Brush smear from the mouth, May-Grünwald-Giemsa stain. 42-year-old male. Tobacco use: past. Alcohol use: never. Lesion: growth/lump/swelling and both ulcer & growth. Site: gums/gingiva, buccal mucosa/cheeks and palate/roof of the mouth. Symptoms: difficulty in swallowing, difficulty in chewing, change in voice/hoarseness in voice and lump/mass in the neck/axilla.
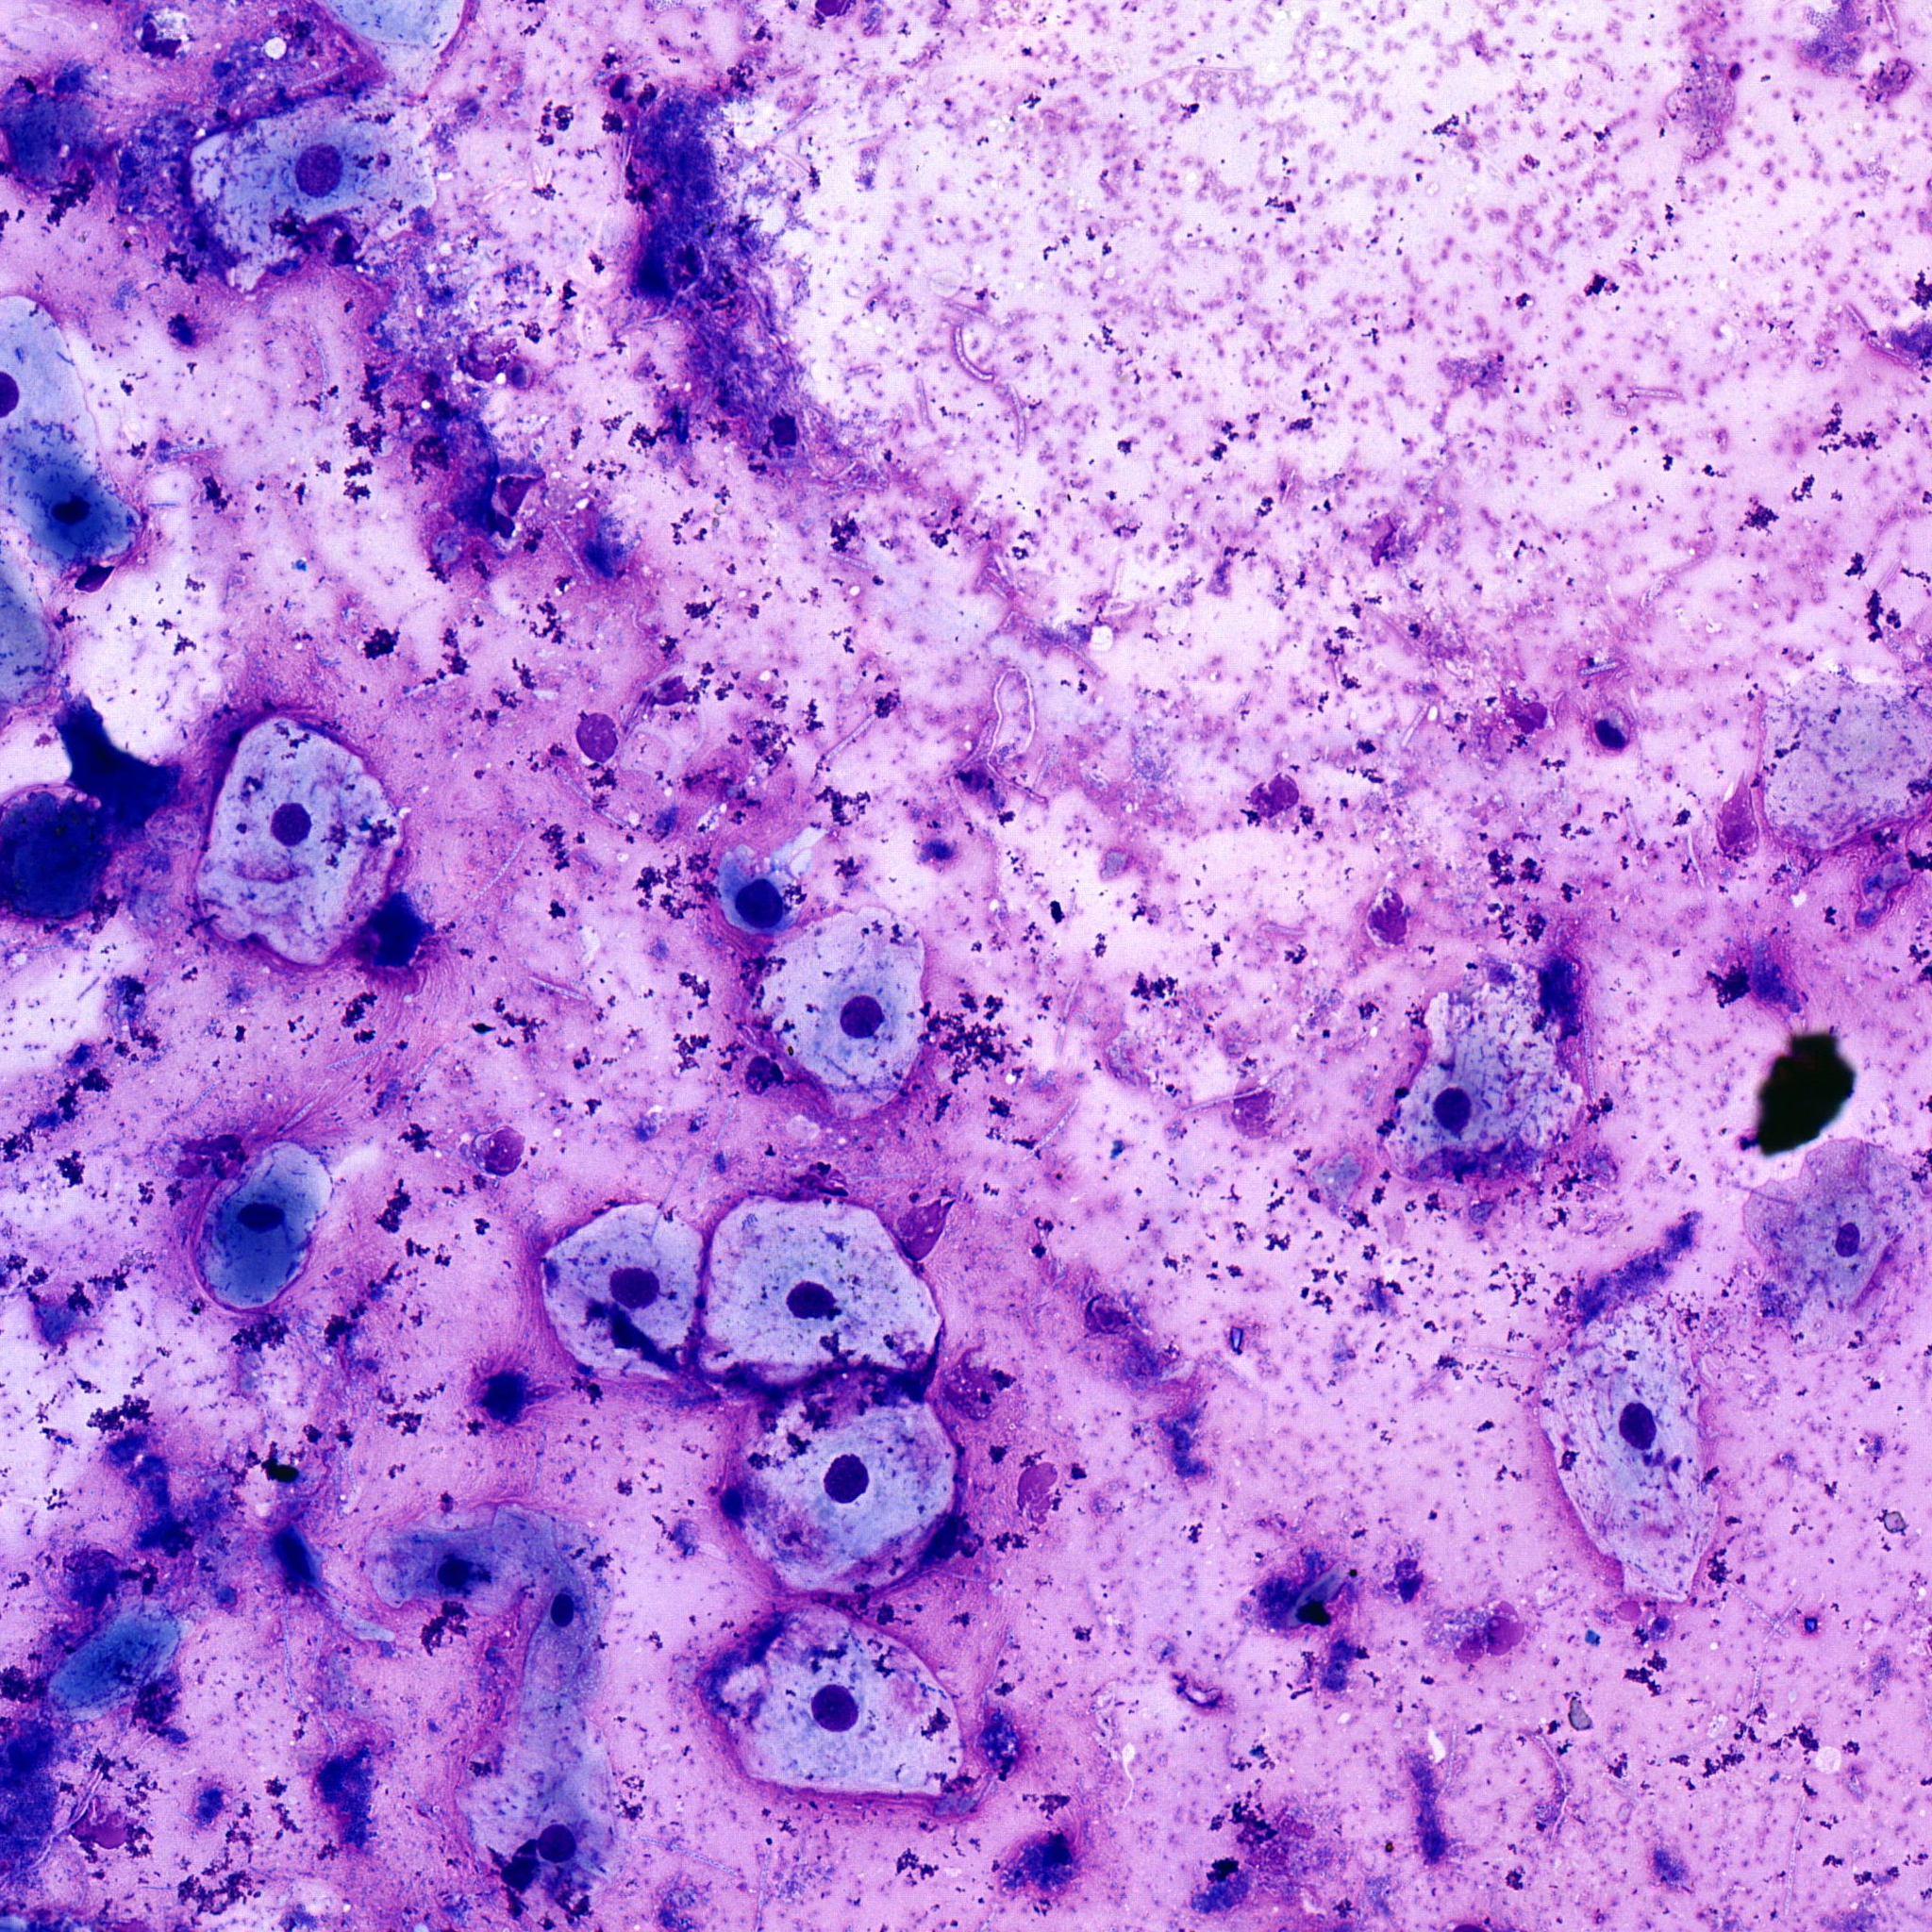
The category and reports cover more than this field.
Sample category II or III (scale I to IV): changes from mild to suspicious, short of a definite malignant diagnosis.
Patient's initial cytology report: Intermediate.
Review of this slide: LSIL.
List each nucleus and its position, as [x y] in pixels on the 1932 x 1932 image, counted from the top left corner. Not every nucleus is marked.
Nuclei: [319 169]; [71 510]; [291 824]; [759 904]; [862 1016]; [1451 1111]; [263 1217]; [634 1288]; [814 1300]; [500 1395]; [1637 1426]; [846 1478]; [452 1574]; [562 1611]; [834 1707]; [558 1843]